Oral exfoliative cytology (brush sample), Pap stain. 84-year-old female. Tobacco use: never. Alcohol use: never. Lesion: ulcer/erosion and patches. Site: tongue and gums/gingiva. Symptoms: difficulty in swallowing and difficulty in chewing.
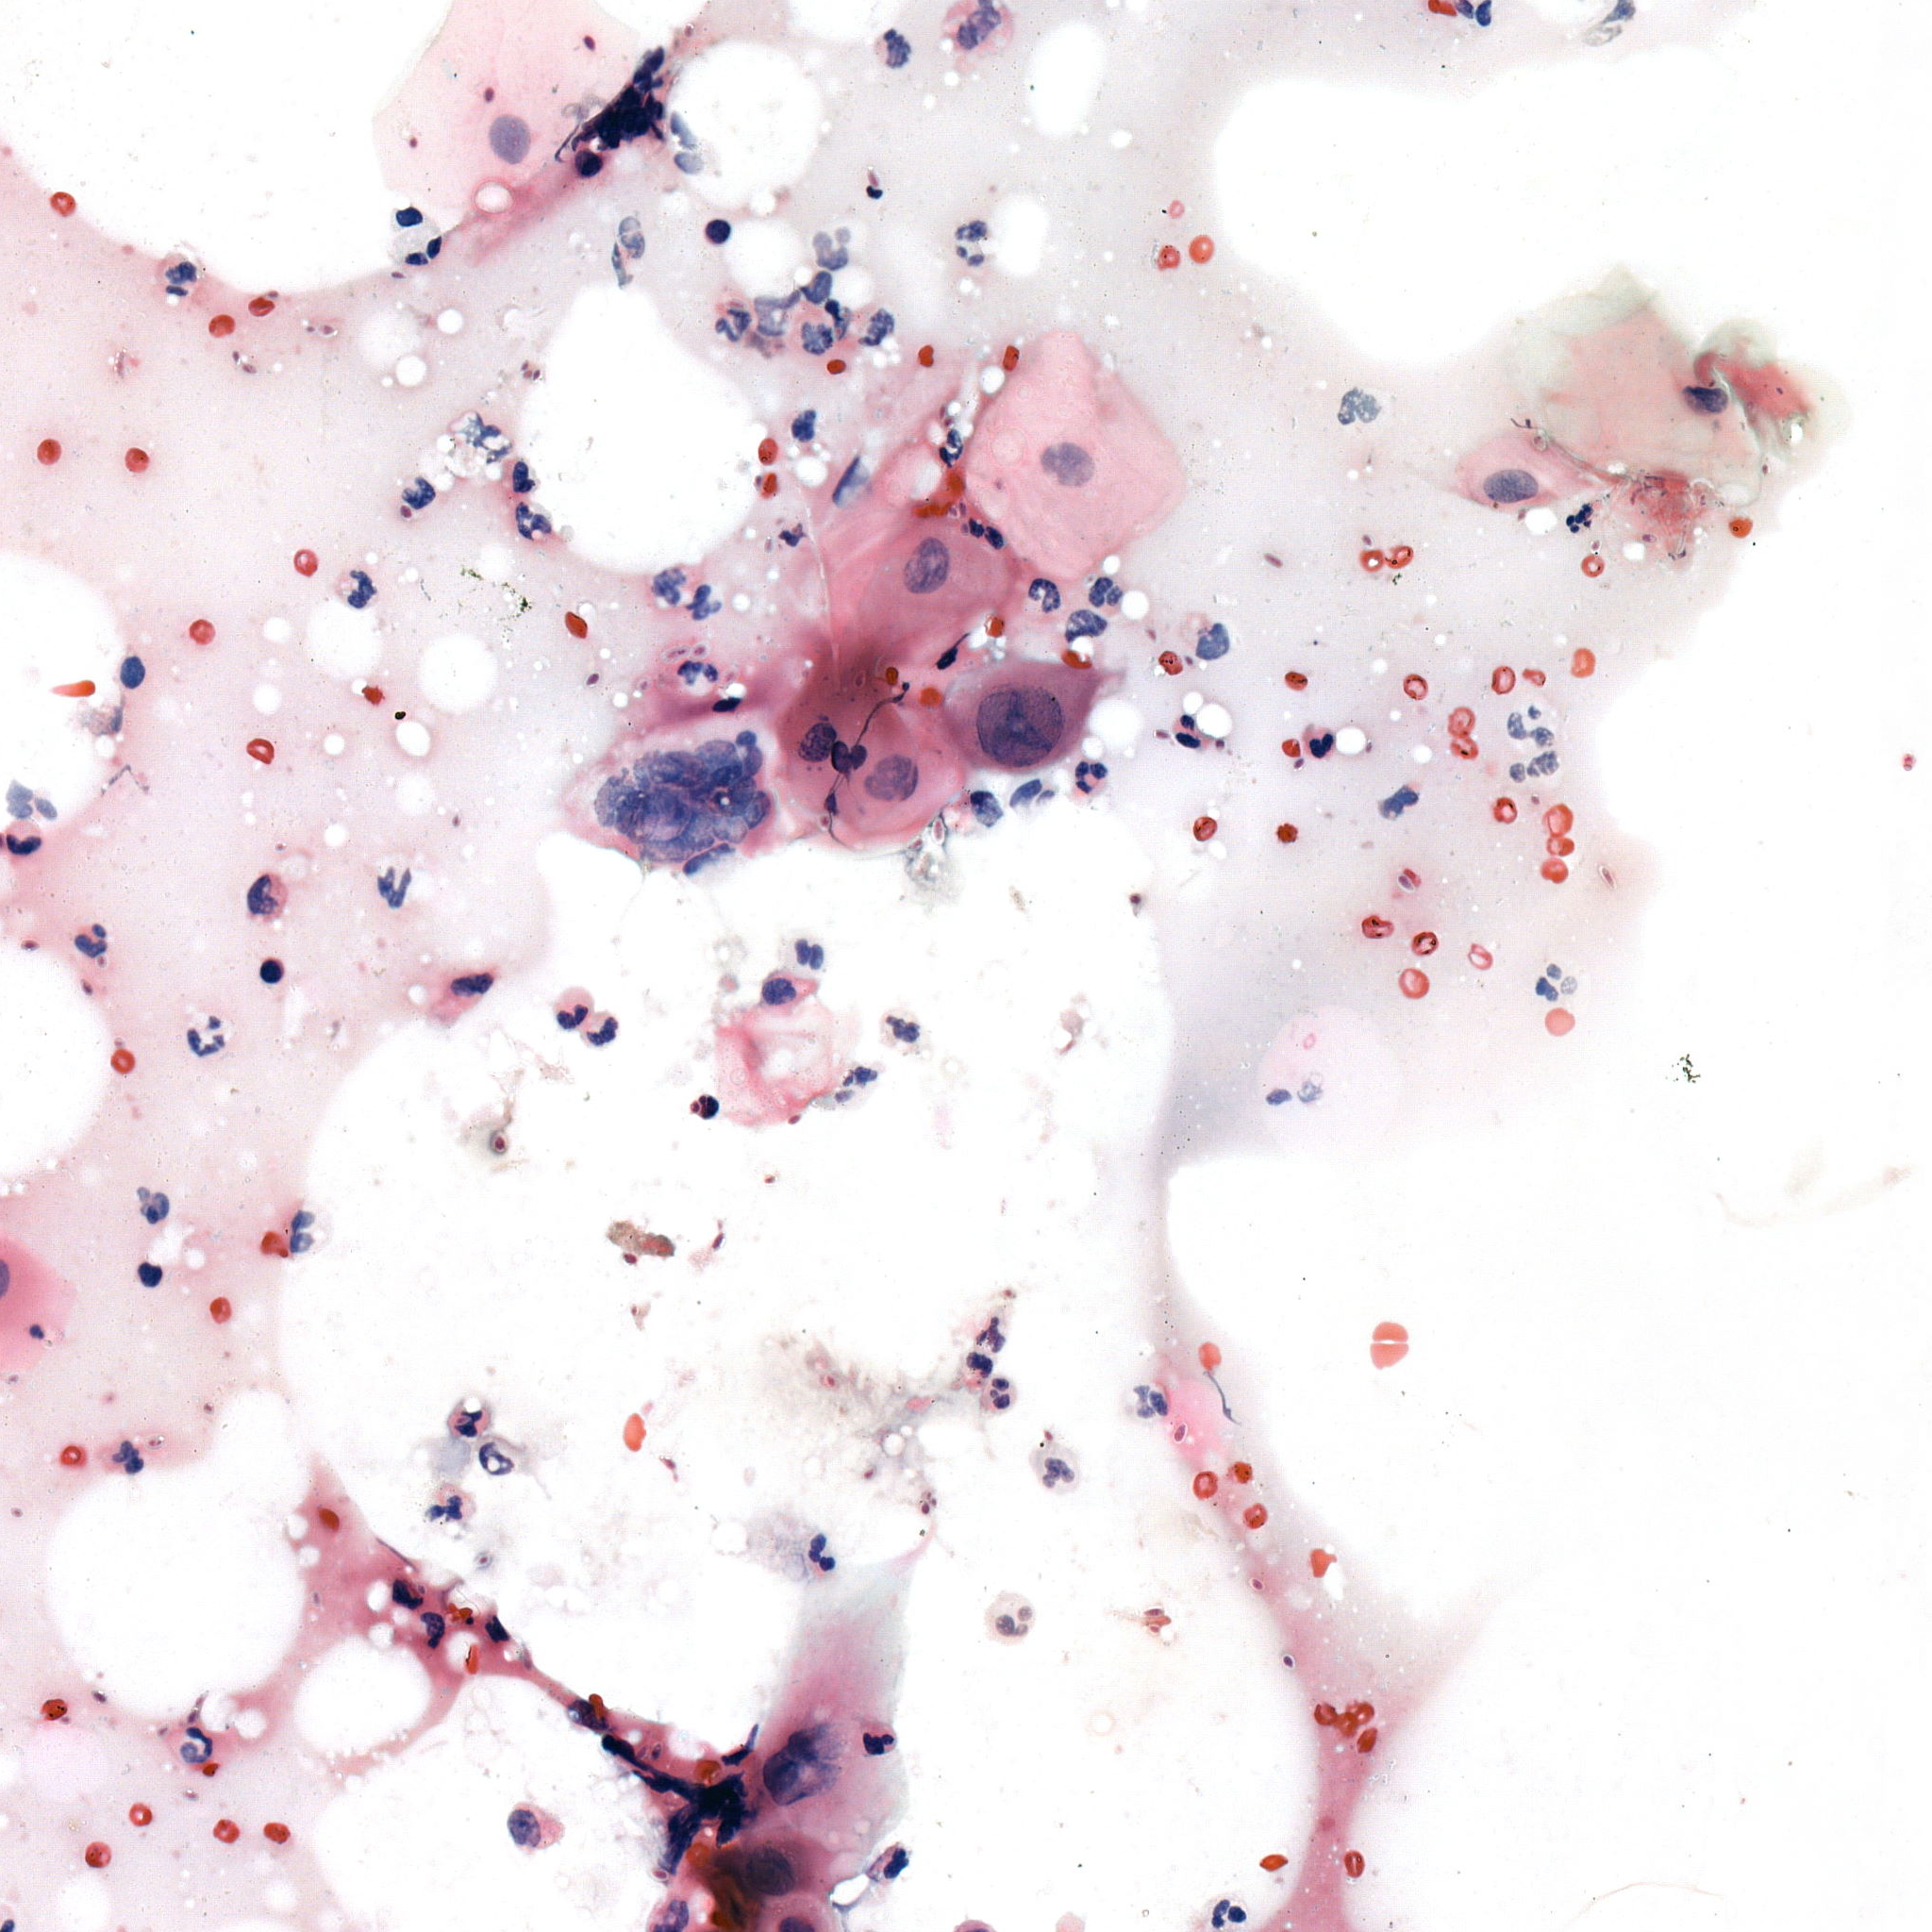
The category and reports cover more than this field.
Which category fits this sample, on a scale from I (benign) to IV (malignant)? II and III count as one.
Category II or III: mild changes up to atypical or suspicious cells, not definitely malignant.
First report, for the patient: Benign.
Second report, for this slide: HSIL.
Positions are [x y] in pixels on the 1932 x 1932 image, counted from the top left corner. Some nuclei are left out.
Nuclei: [509 138]; [1706 399]; [1068 466]; [1511 487]; [926 565]; [1021 725]; [891 779]; [780 1772]; [770 1869]